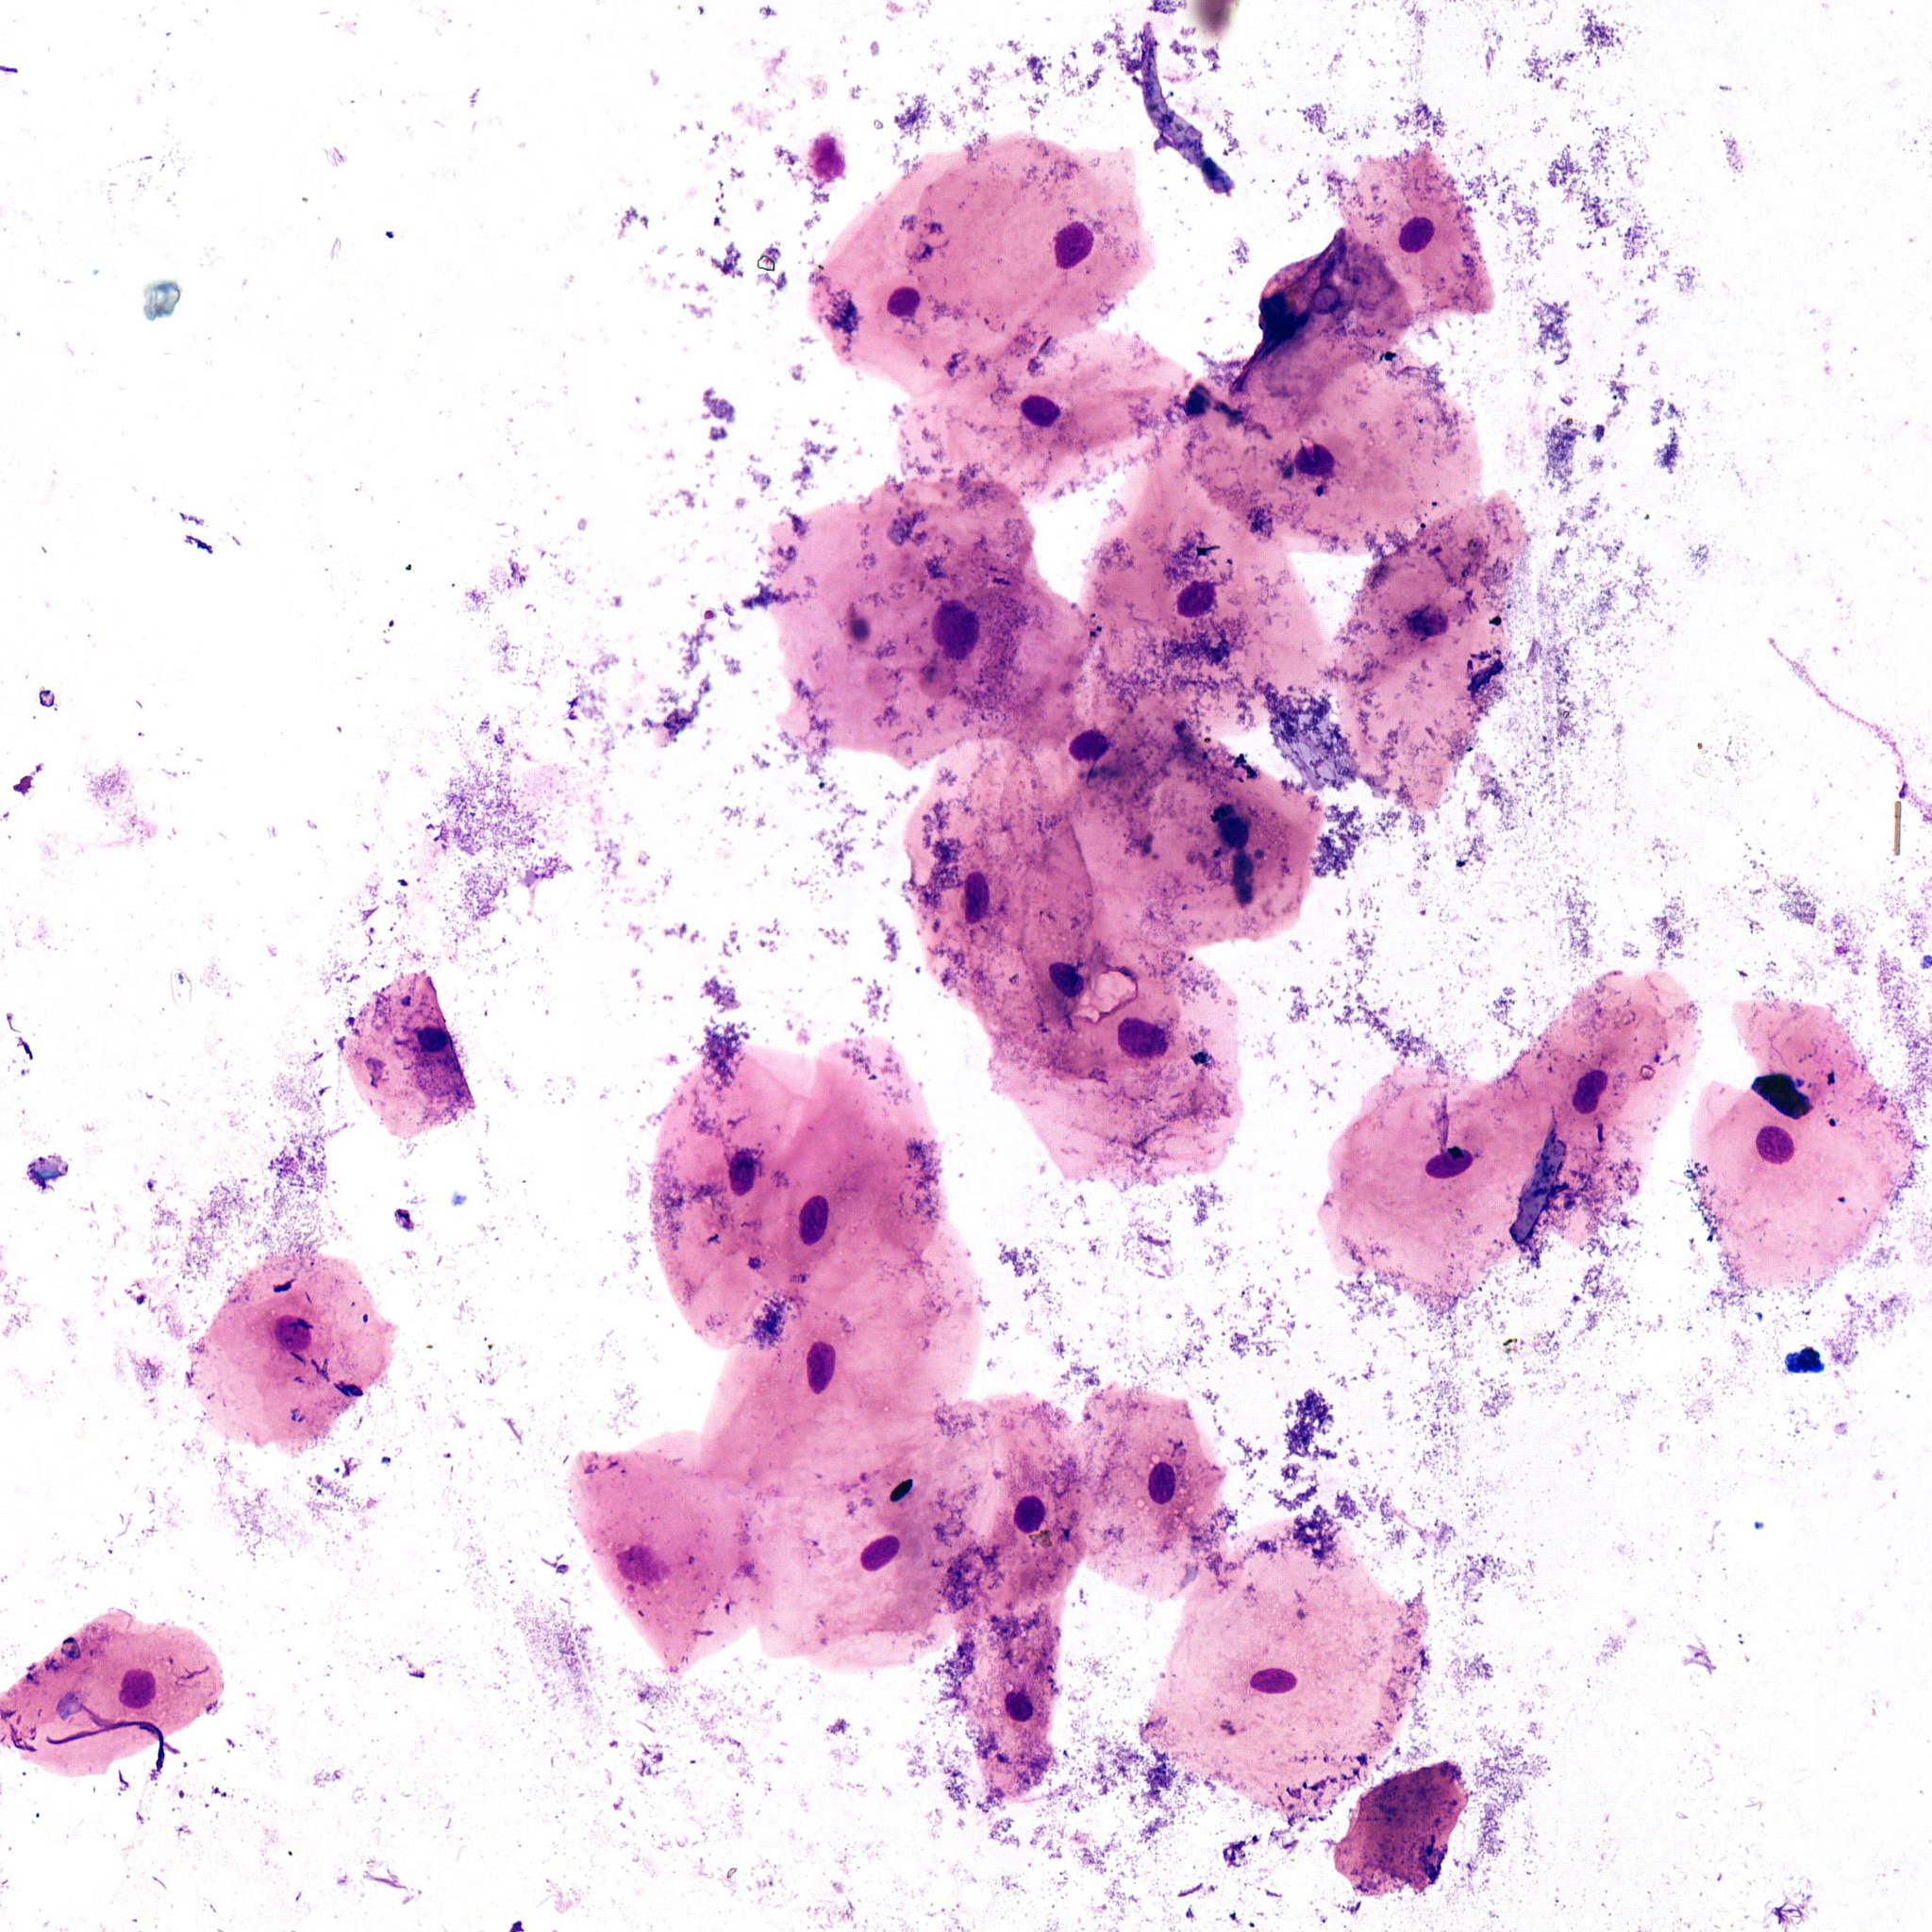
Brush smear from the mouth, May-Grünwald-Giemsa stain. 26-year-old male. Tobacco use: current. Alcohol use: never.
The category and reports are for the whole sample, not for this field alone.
Sample category I (scale I to IV): benign squamous cells without atypia.
First report, for the patient: Normal.
Second report, for this slide: NILM.
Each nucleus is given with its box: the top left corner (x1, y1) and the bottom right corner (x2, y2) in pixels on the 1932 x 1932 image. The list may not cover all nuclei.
Nuclei: x1=1398, y1=216, x2=1435, y2=253; x1=1053, y1=222, x2=1093, y2=269; x1=887, y1=287, x2=921, y2=319; x1=1020, y1=394, x2=1060, y2=427; x1=1293, y1=443, x2=1335, y2=477; x1=1176, y1=580, x2=1215, y2=617; x1=1408, y1=607, x2=1447, y2=635; x1=933, y1=601, x2=978, y2=658; x1=1069, y1=728, x2=1110, y2=763; x1=1216, y1=815, x2=1250, y2=849; x1=962, y1=871, x2=990, y2=923; x1=1049, y1=962, x2=1081, y2=995; x1=1117, y1=1018, x2=1168, y2=1058; x1=418, y1=1028, x2=448, y2=1051; x1=1574, y1=1072, x2=1607, y2=1113; x1=1756, y1=1124, x2=1794, y2=1164; x1=1424, y1=1145, x2=1474, y2=1179; x1=728, y1=1148, x2=759, y2=1194; x1=798, y1=1195, x2=829, y2=1244; x1=274, y1=1316, x2=311, y2=1357; x1=806, y1=1341, x2=836, y2=1393; x1=1147, y1=1461, x2=1176, y2=1504; x1=1013, y1=1495, x2=1046, y2=1533; x1=859, y1=1534, x2=900, y2=1571; x1=615, y1=1544, x2=664, y2=1585; x1=1249, y1=1667, x2=1296, y2=1694; x1=119, y1=1669, x2=156, y2=1708; x1=1004, y1=1690, x2=1035, y2=1722